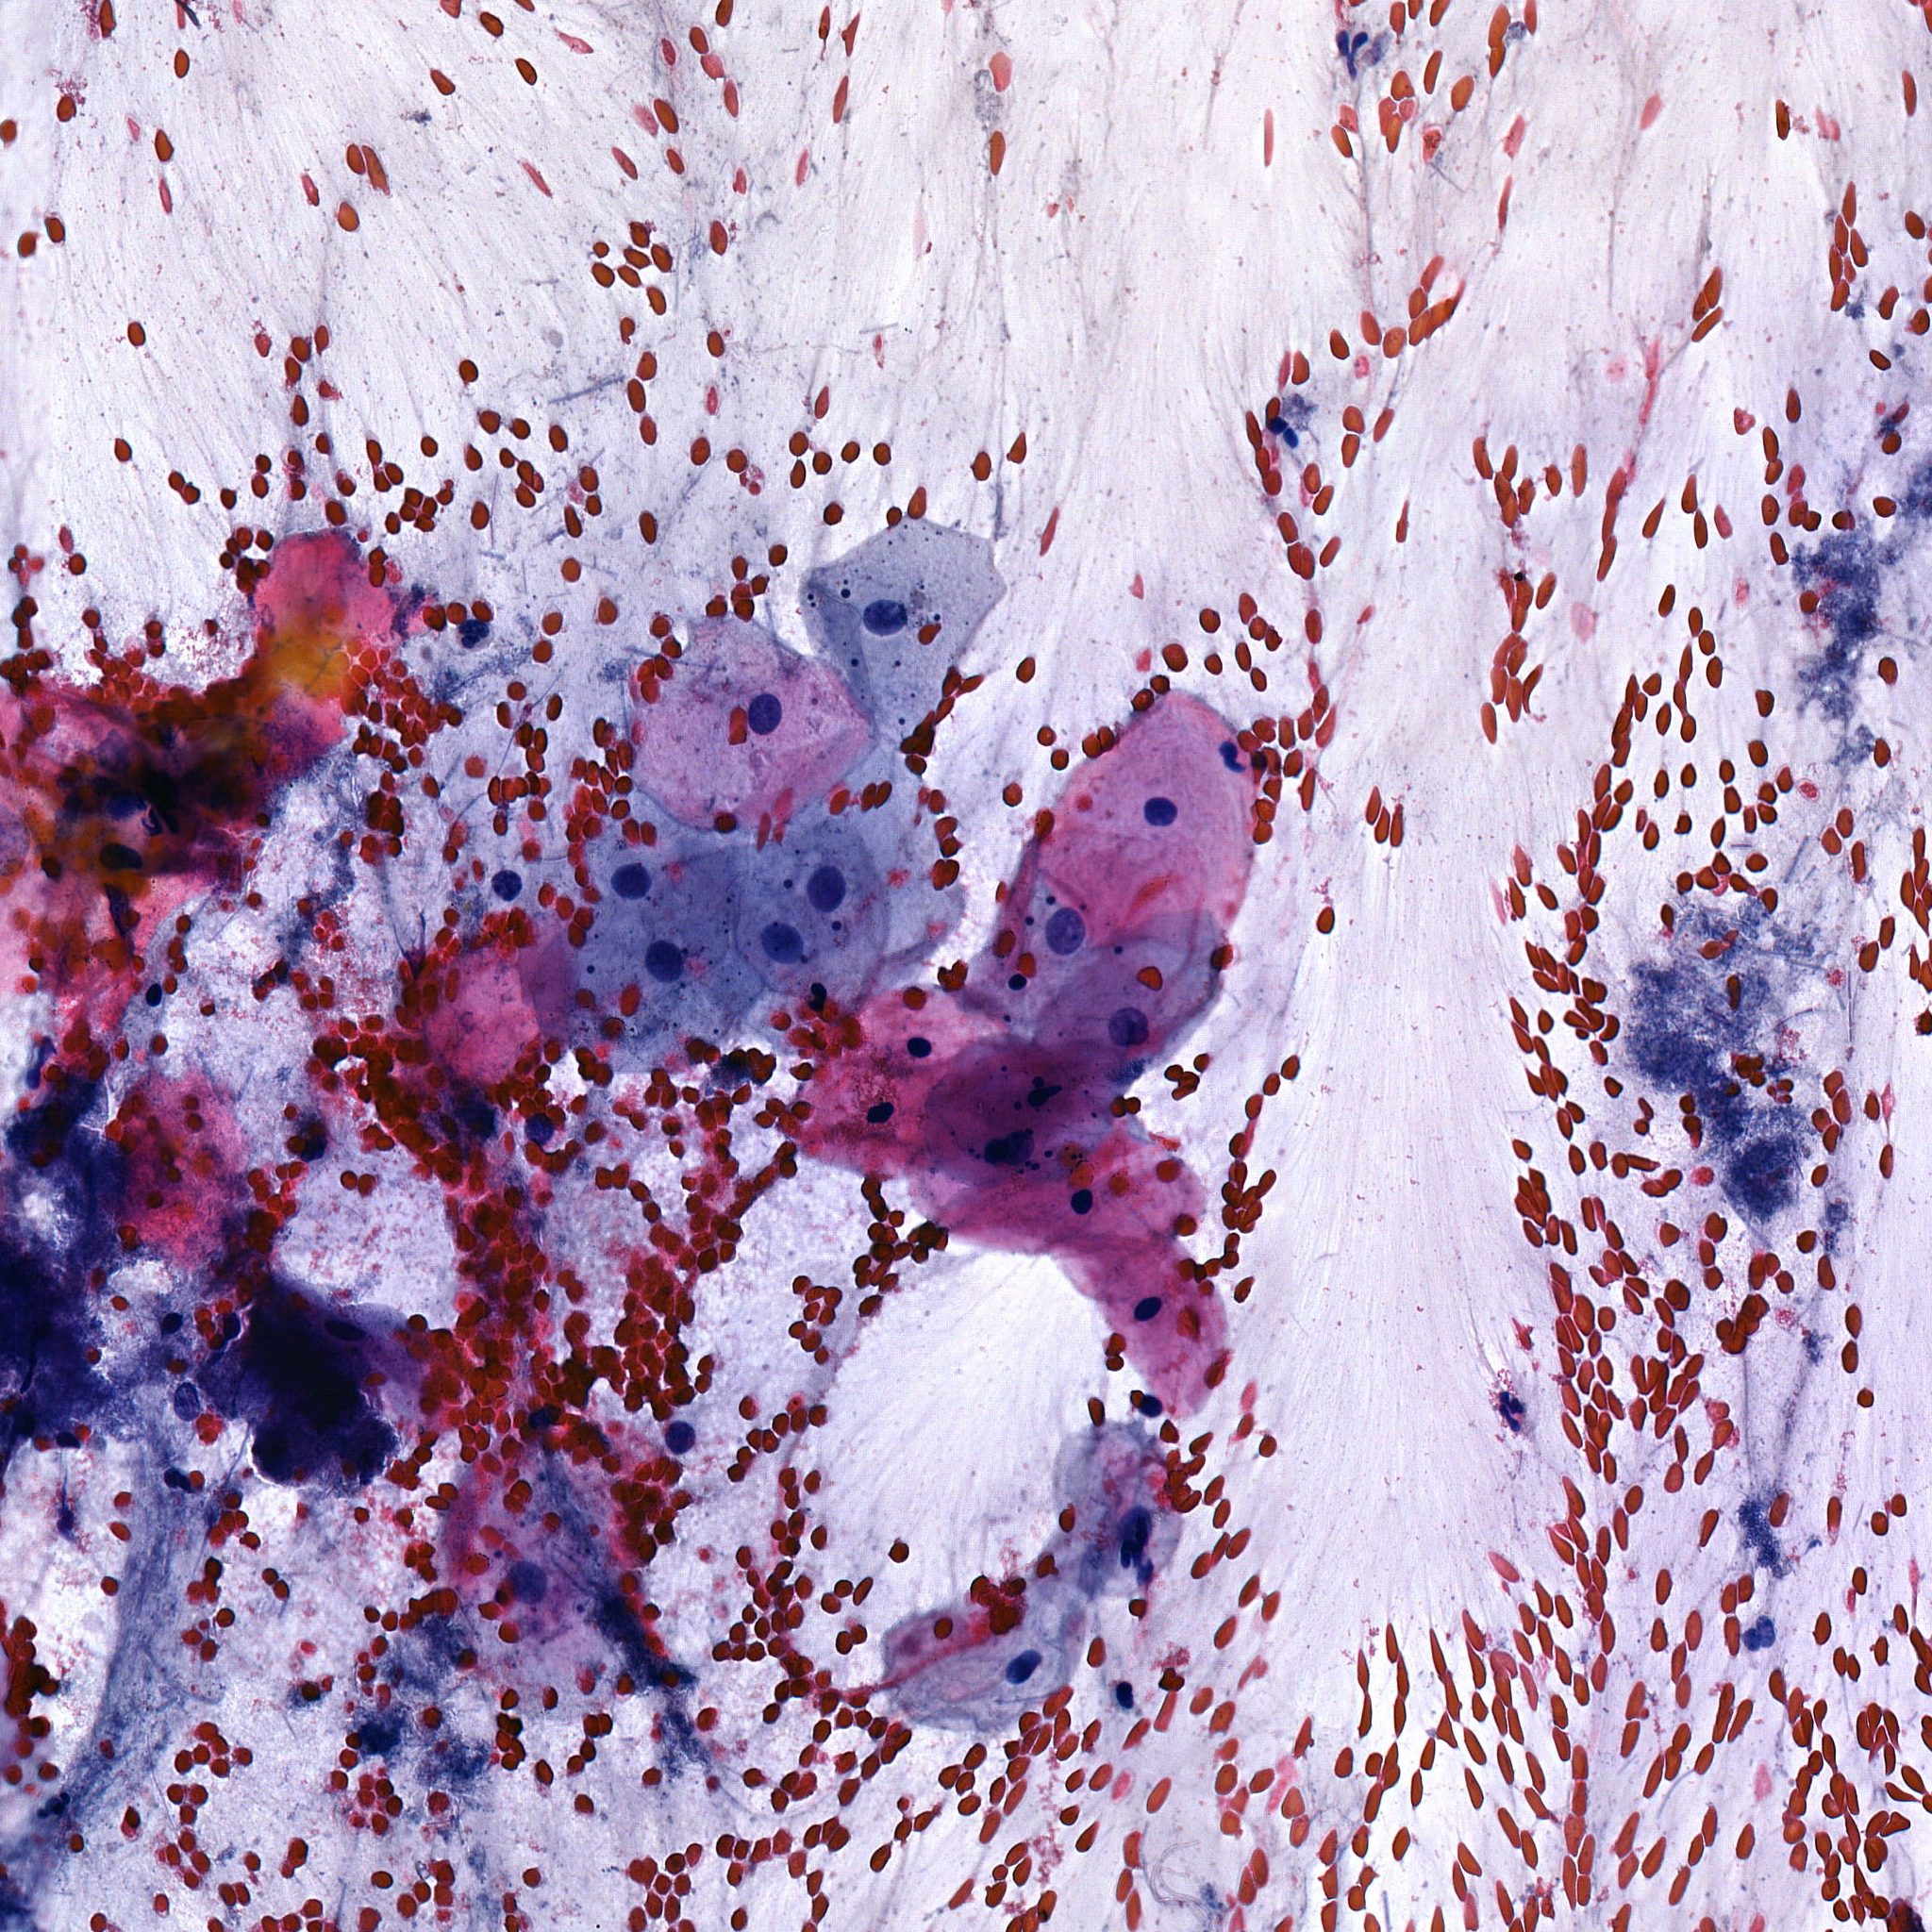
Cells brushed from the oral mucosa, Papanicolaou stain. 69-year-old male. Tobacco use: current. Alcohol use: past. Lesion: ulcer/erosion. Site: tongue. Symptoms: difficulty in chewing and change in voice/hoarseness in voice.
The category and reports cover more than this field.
Sample category II or III (scale I to IV): changes from mild to suspicious, short of a definite malignant diagnosis.
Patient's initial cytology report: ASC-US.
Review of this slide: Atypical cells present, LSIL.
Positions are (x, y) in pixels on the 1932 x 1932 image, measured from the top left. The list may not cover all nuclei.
Nuclei: (884, 617); (765, 714); (1161, 811); (123, 857); (630, 881); (826, 889); (1066, 932); (782, 942); (664, 961); (1128, 1028); (919, 1048); (880, 1113); (1020, 1148); (997, 1151); (1082, 1201); (1148, 1308); (345, 1331); (1135, 1525); (528, 1583); (1024, 1668)